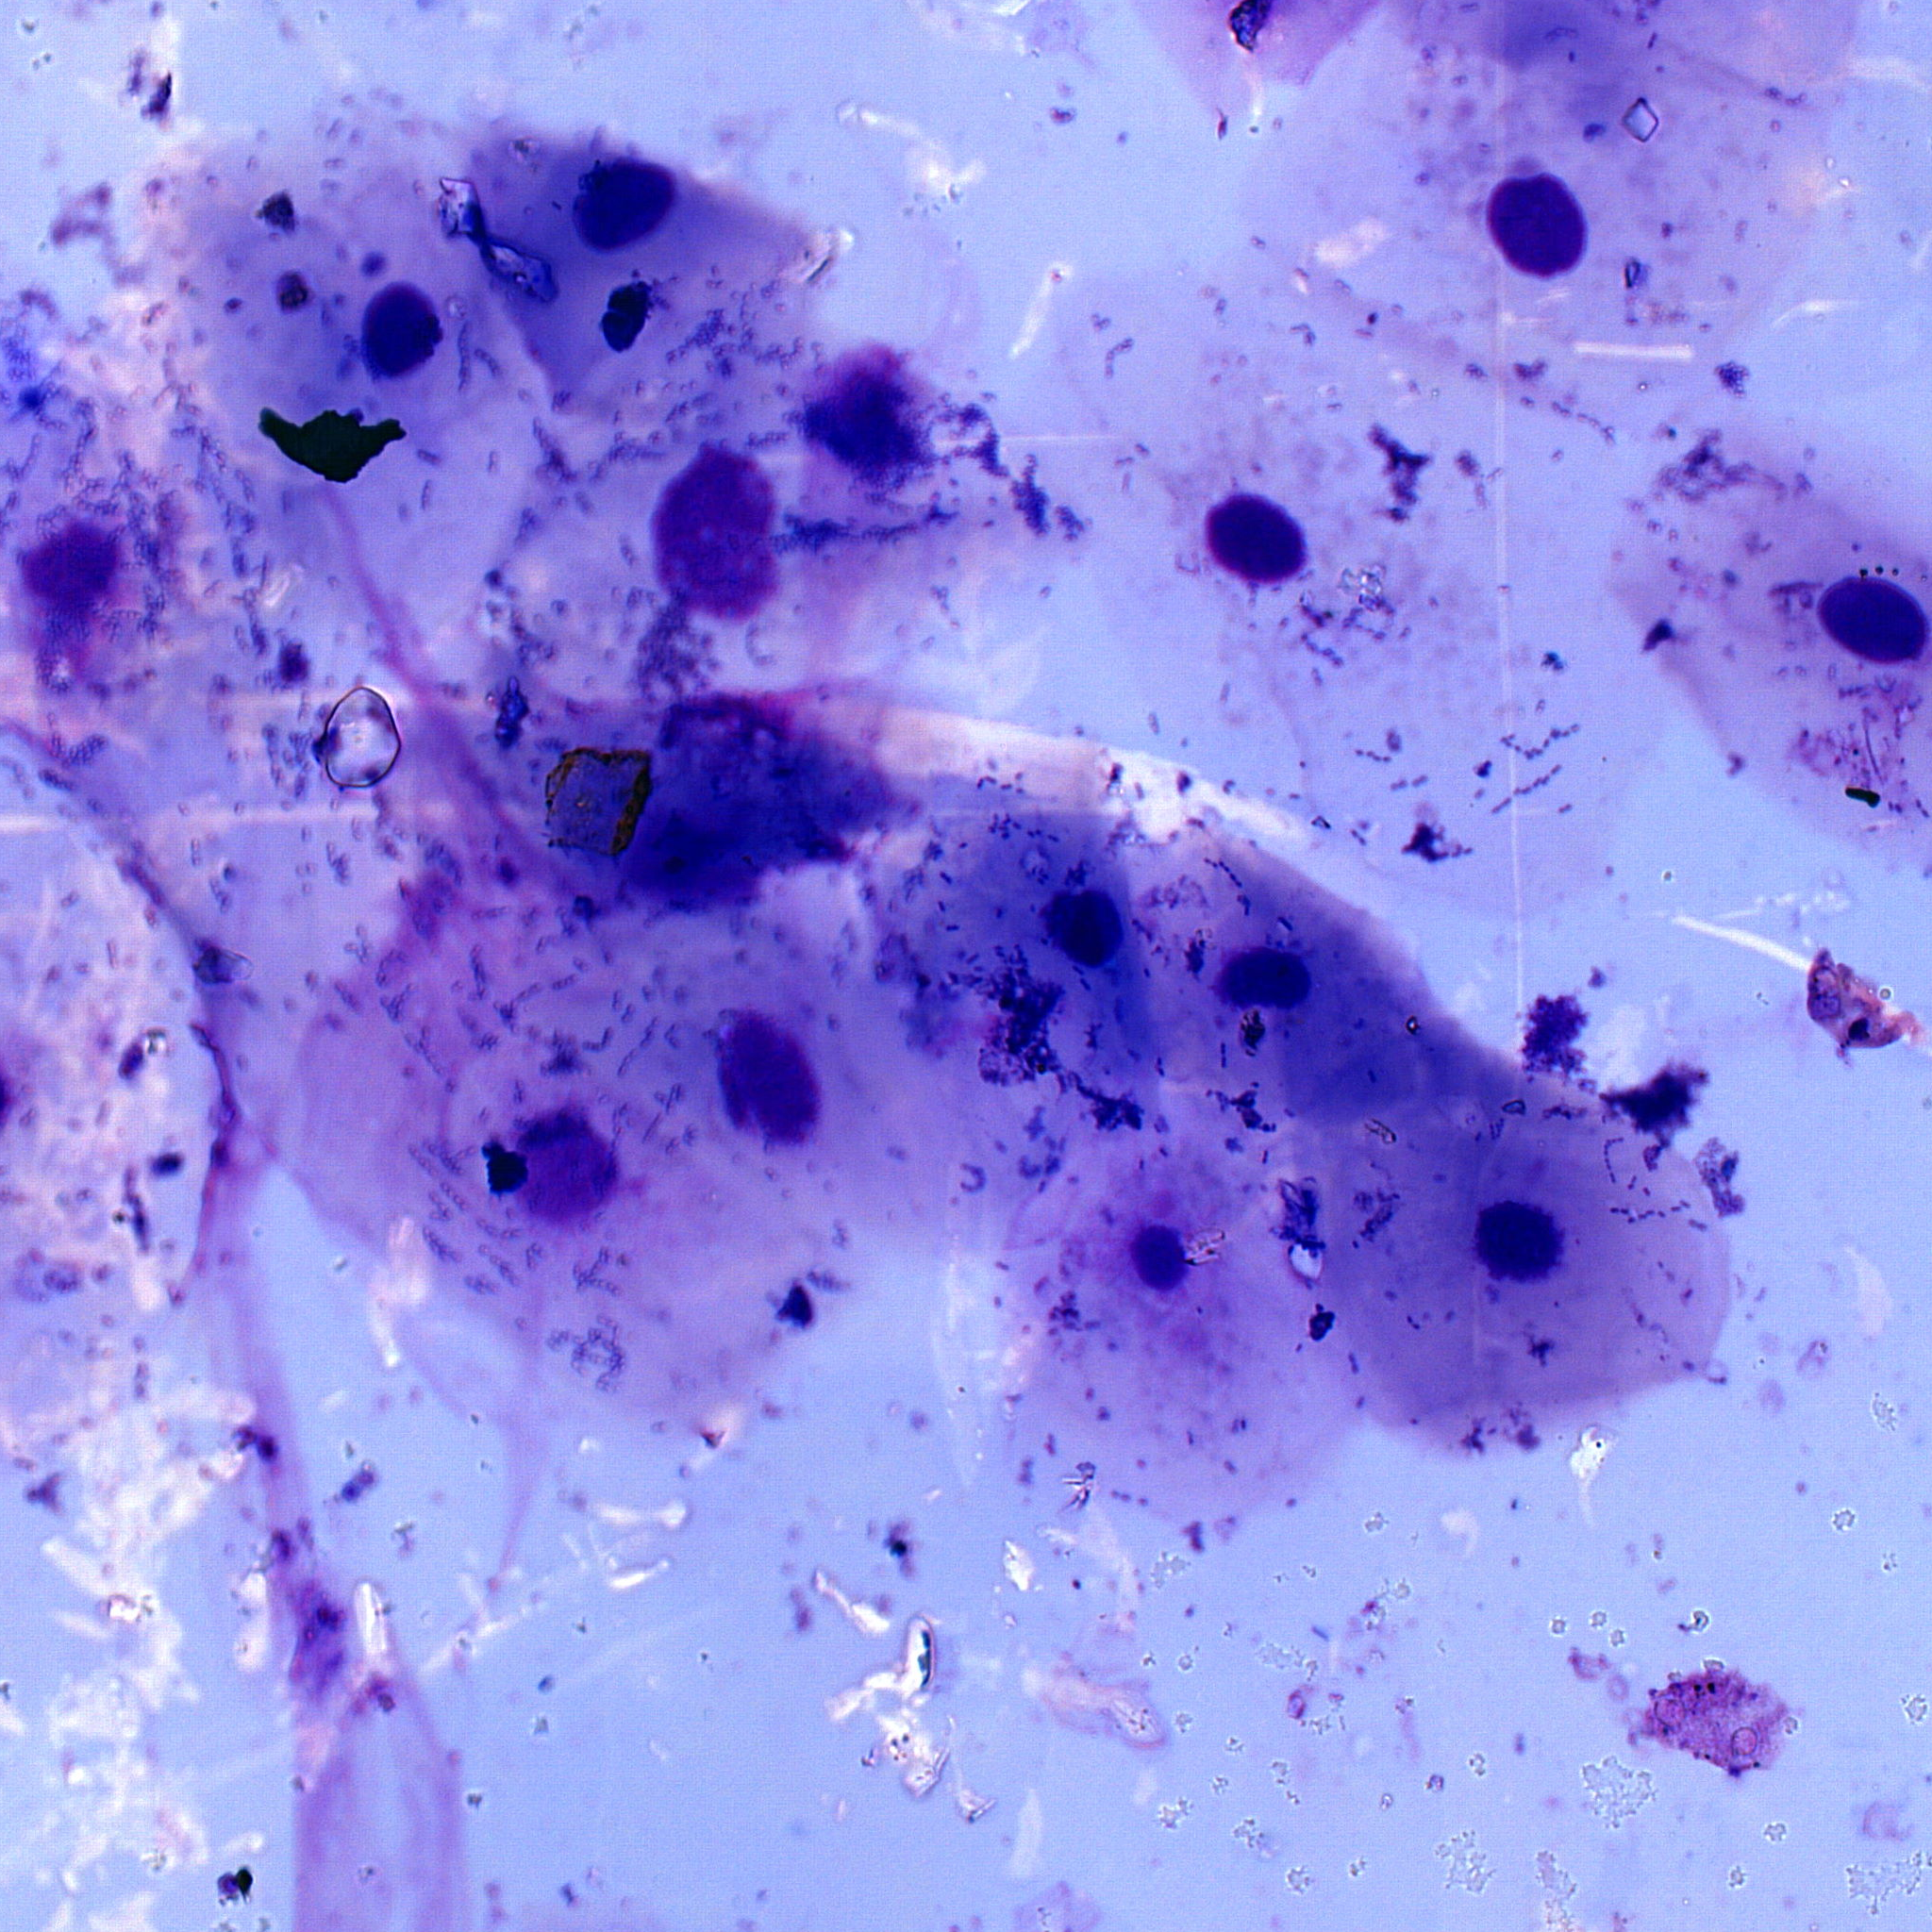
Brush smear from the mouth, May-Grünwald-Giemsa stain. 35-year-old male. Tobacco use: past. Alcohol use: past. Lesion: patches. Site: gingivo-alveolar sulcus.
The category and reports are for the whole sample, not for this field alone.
Cytological category of the sample: II or III of IV, mild changes up to atypical or suspicious cells, not definitely malignant.
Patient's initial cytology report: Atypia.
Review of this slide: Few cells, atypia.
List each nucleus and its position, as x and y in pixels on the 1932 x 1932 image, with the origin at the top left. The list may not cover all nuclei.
Nuclei: x=1536, y=225; x=1872, y=618; x=567, y=1167; x=1159, y=1257